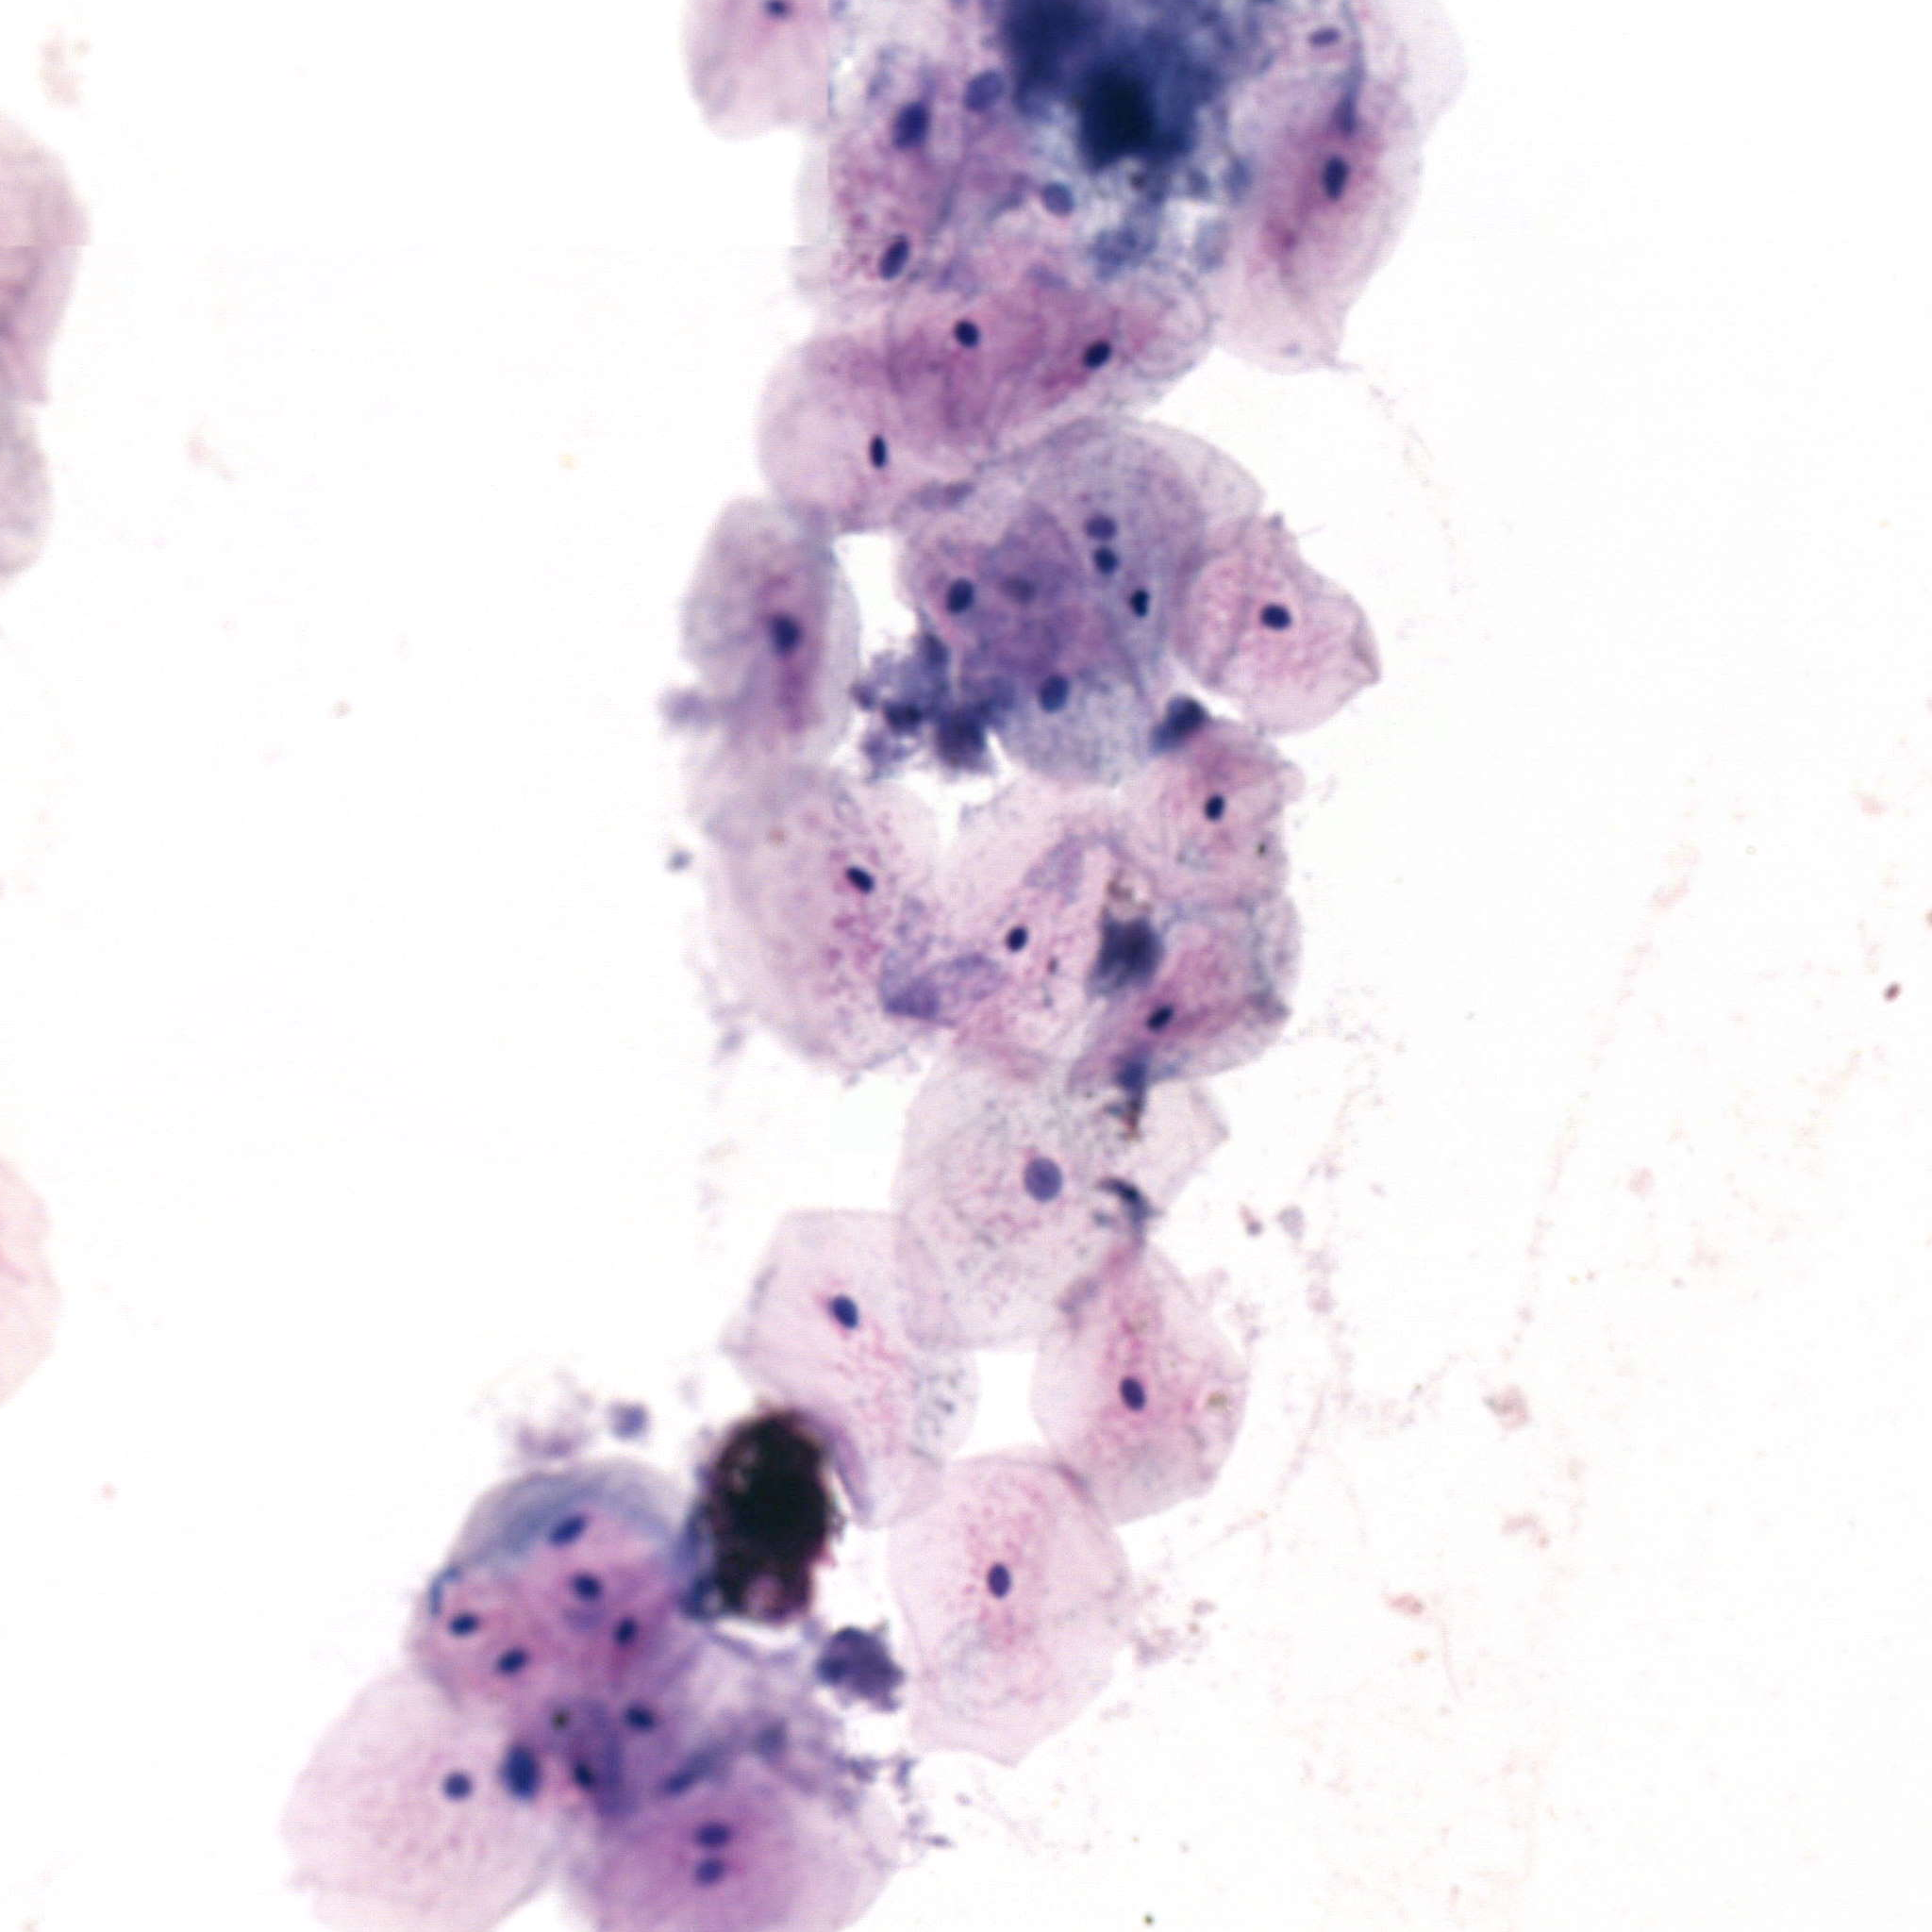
Cells brushed from the oral mucosa, Pap stain.
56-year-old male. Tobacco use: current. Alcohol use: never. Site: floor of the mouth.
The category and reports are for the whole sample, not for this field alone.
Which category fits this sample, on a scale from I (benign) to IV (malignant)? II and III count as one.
Category II or III: mild changes up to atypical or suspicious cells, not definitely malignant.
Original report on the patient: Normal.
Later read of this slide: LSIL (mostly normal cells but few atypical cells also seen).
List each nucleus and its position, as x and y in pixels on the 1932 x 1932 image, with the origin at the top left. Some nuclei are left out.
Nuclei: x=986, y=91; x=911, y=125; x=1336, y=178; x=1059, y=201; x=894, y=257; x=966, y=334; x=1097, y=354; x=1102, y=527; x=1107, y=562; x=959, y=596; x=1275, y=616; x=784, y=634; x=1056, y=693; x=1216, y=807; x=859, y=880; x=1018, y=938; x=1160, y=1017; x=1042, y=1178; x=844, y=1312; x=1133, y=1394; x=570, y=1529; x=999, y=1580; x=589, y=1587; x=464, y=1624; x=513, y=1661; x=639, y=1718; x=520, y=1772; x=457, y=1786; x=715, y=1834; x=709, y=1871